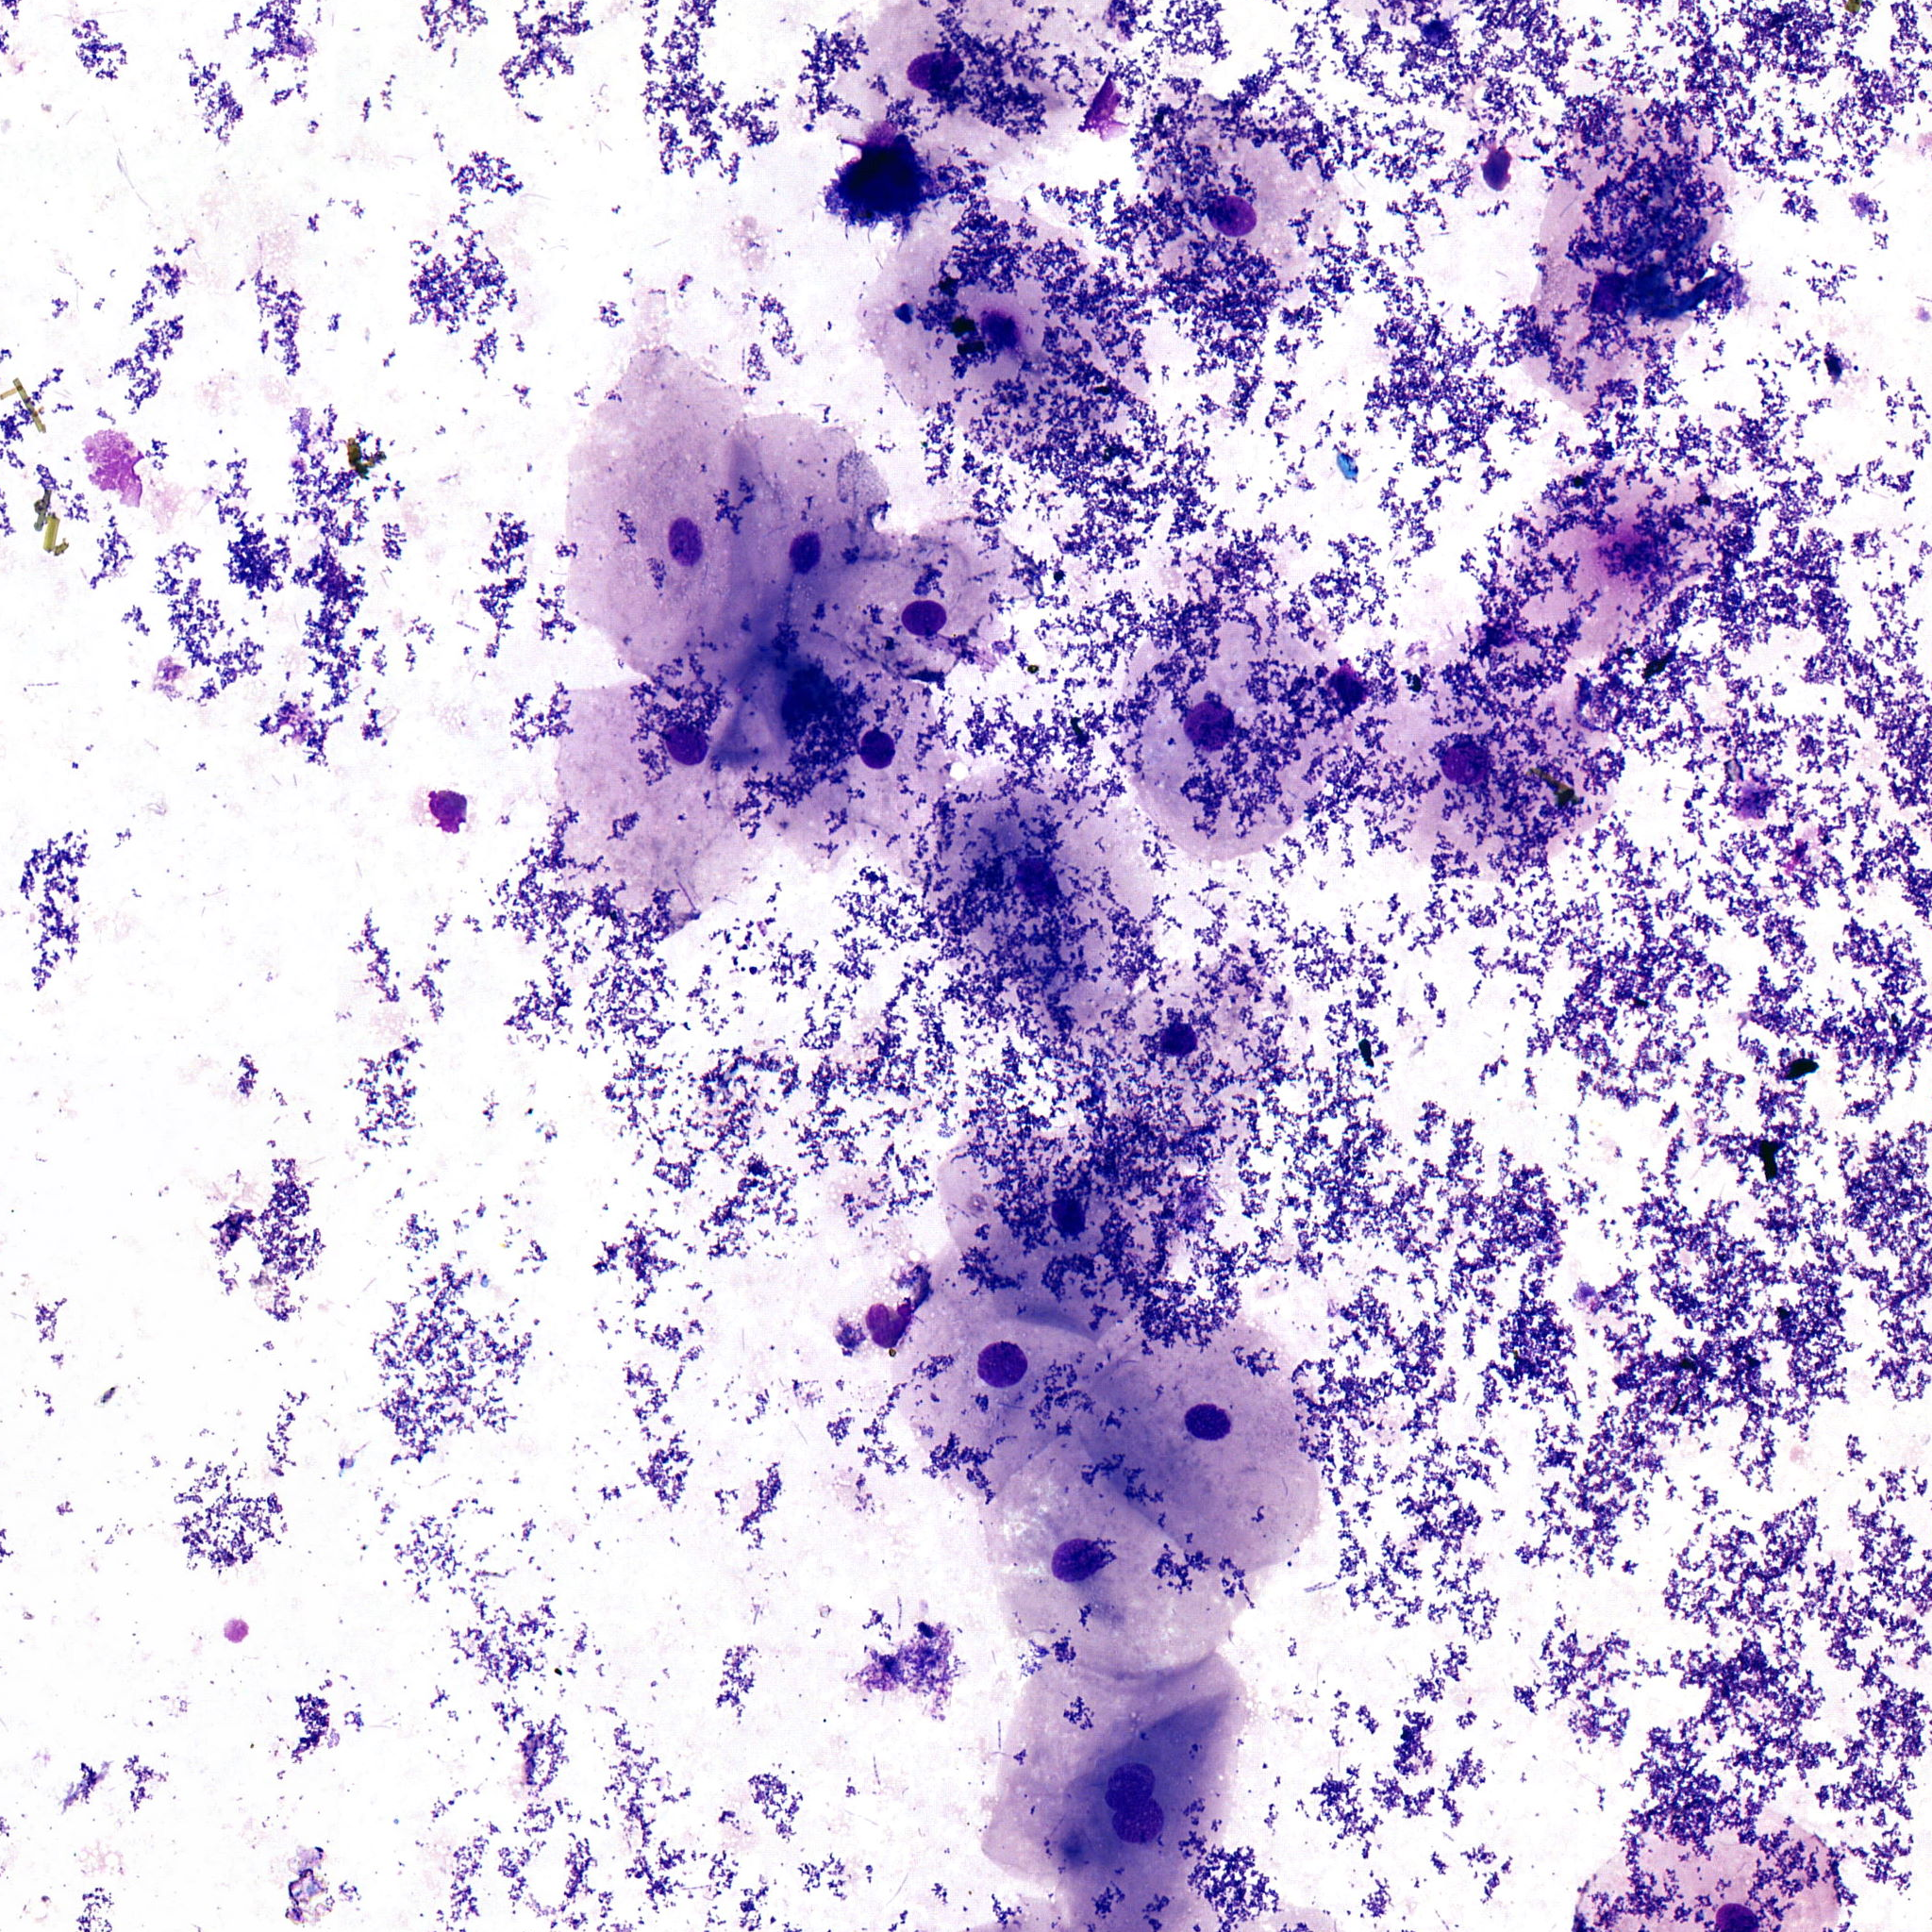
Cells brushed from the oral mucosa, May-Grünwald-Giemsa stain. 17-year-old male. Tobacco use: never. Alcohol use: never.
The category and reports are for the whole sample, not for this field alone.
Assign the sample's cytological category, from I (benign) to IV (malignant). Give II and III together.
Category I: normal or benign squamous epithelial cells, no cytological atypia.
Original report on the patient: Normal.
Later read of this slide: NILM.
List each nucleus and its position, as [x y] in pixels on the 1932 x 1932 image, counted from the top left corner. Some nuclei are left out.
Nuclei: [935 72]; [1232 216]; [685 543]; [804 553]; [924 617]; [1209 725]; [688 745]; [877 749]; [1466 763]; [1178 1040]; [1002 1365]; [1208 1422]; [1079 1559]; [1130 1784]; [1138 1822]; [1738 1918]